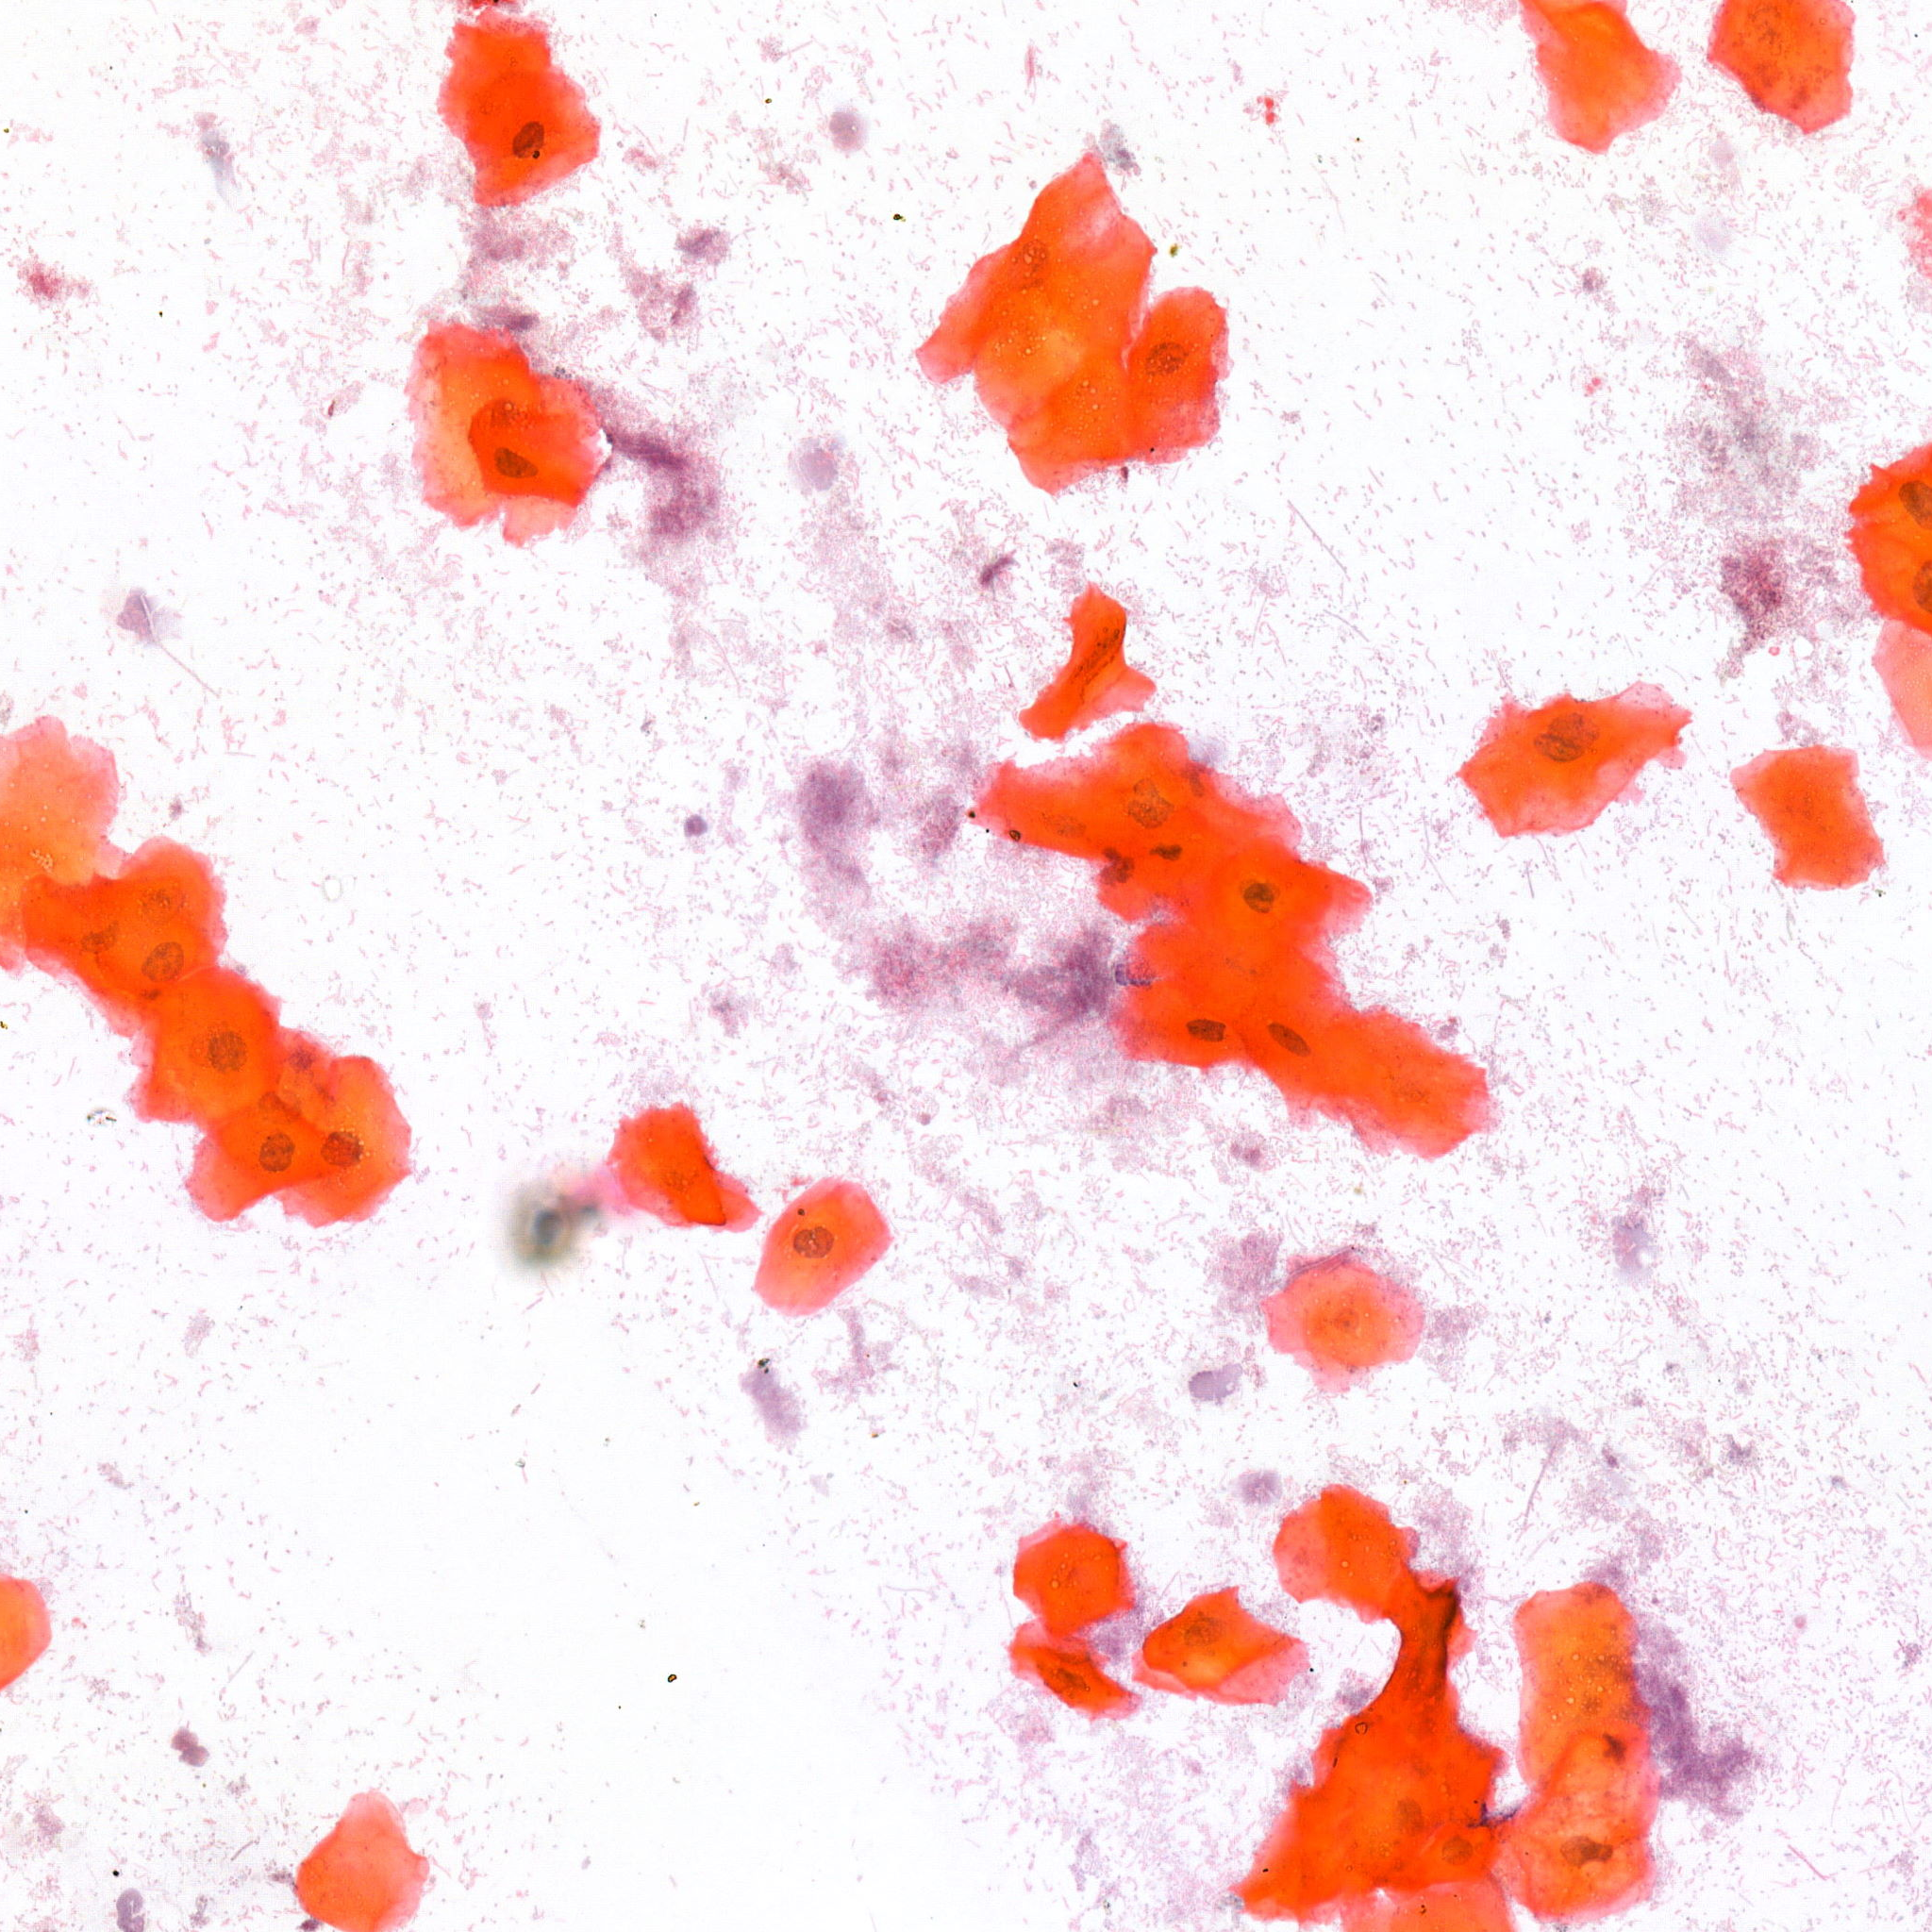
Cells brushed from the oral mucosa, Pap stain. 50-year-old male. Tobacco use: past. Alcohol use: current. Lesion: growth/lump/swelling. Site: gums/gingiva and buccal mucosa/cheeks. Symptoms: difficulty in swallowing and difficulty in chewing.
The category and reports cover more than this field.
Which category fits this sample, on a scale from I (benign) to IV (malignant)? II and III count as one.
Category I: benign squamous cells without atypia.
Original report on the patient: Focal dense lymphocytic infiltrate with fibrosis.
Later read of this slide: Normal, cluster.
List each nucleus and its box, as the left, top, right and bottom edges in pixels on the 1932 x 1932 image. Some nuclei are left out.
Nuclei: left=513, top=121, right=544, bottom=158; left=1017, top=241, right=1049, bottom=274; left=1145, top=342, right=1187, bottom=375; left=489, top=398, right=516, bottom=427; left=491, top=449, right=536, bottom=480; left=1899, top=481, right=1932, bottom=530; left=1911, top=560, right=1932, bottom=610; left=1535, top=715, right=1604, bottom=765; left=1127, top=779, right=1173, bottom=827; left=1241, top=882, right=1280, bottom=914; left=80, top=923, right=119, bottom=953; left=142, top=941, right=184, bottom=982; left=1186, top=1018, right=1225, bottom=1042; left=1268, top=1022, right=1311, bottom=1057; left=208, top=1031, right=248, bottom=1074; left=261, top=1092, right=299, bottom=1123; left=324, top=1133, right=359, bottom=1165; left=259, top=1131, right=294, bottom=1173; left=792, top=1226, right=835, bottom=1258; left=1328, top=1306, right=1362, bottom=1334; left=1184, top=1615, right=1223, bottom=1646; left=1055, top=1670, right=1089, bottom=1692; left=1395, top=1796, right=1424, bottom=1837; left=1443, top=1836, right=1474, bottom=1865; left=1563, top=1838, right=1612, bottom=1865